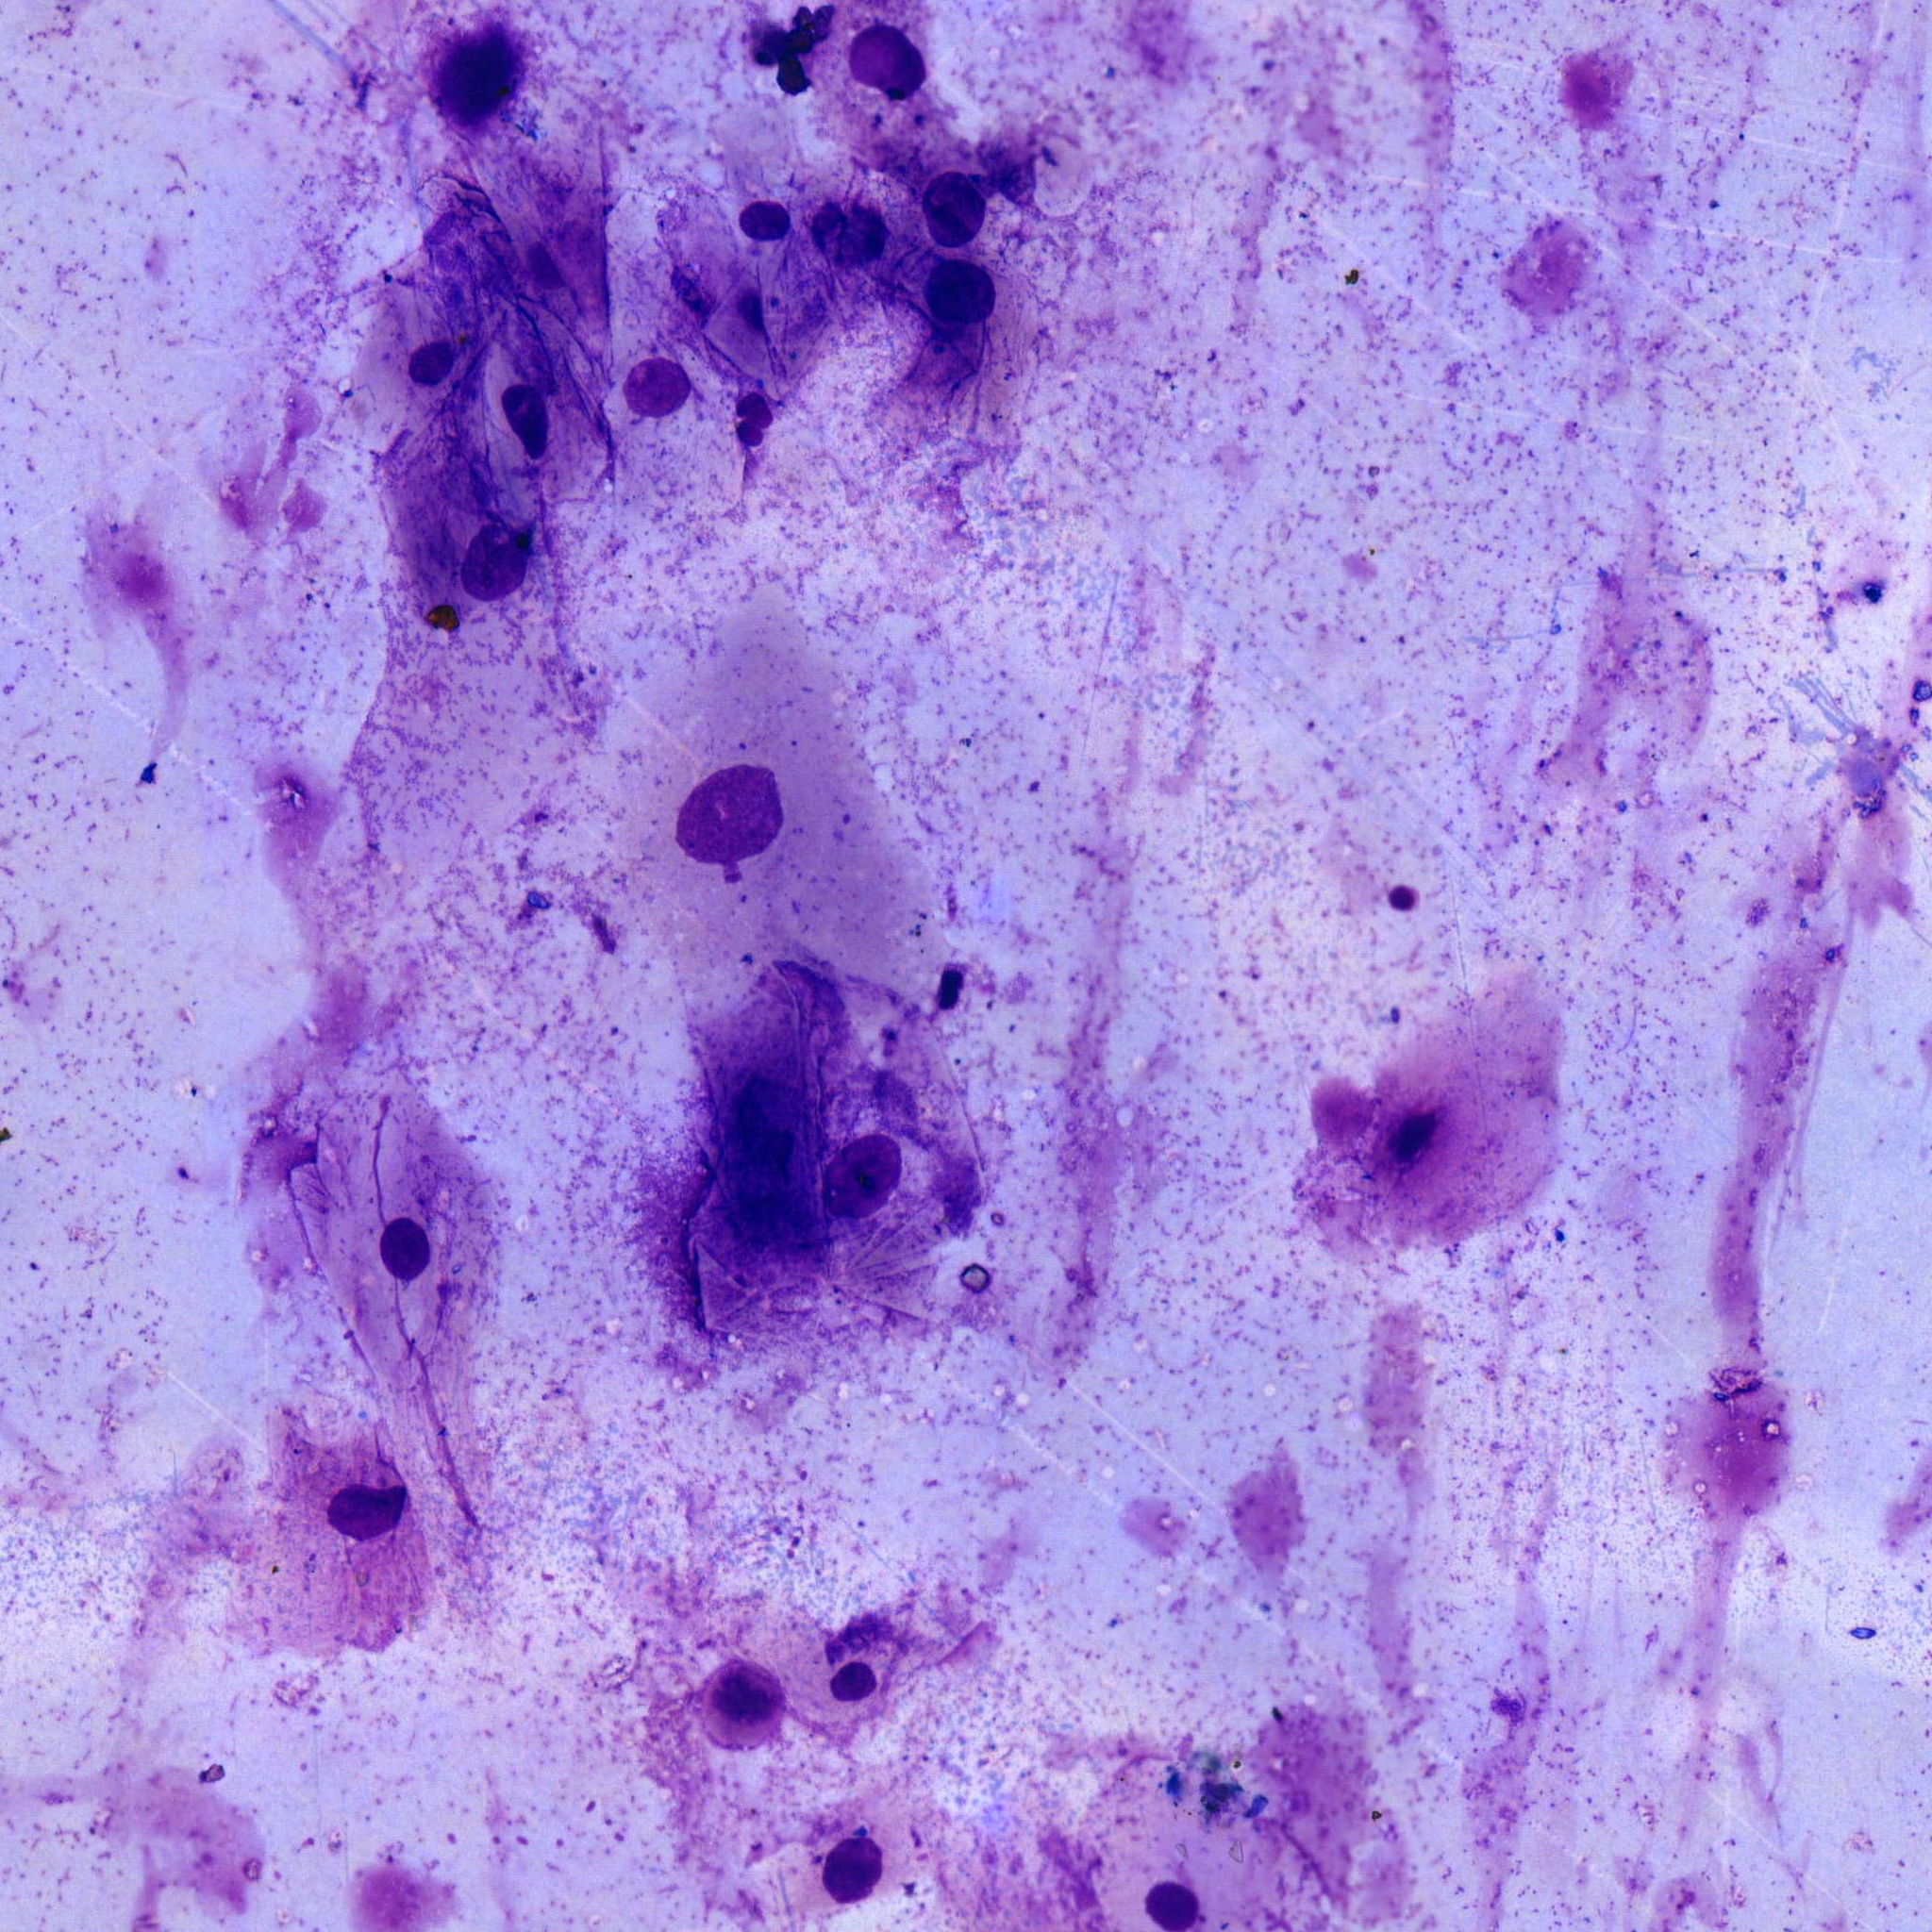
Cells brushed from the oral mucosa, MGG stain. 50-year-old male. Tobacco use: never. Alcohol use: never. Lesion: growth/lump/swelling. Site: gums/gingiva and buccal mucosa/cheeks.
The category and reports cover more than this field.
The sample was graded category IV on a scale from I to IV: malignant cells with marked atypia.
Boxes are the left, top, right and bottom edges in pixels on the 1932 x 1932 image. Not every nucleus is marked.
Nuclei: left=851, top=25, right=924, bottom=98; left=925, top=171, right=984, bottom=245; left=741, top=201, right=791, bottom=240; left=812, top=203, right=887, bottom=266; left=925, top=262, right=994, bottom=323; left=411, top=343, right=452, bottom=383; left=625, top=358, right=687, bottom=414; left=503, top=382, right=548, bottom=458; left=463, top=527, right=527, bottom=599; left=676, top=765, right=782, bottom=864; left=1390, top=1115, right=1435, bottom=1157; left=824, top=1136, right=900, bottom=1221; left=380, top=1219, right=429, bottom=1285; left=326, top=1484, right=406, bottom=1541; left=829, top=1662, right=875, bottom=1701; left=823, top=1837, right=882, bottom=1903; left=1144, top=1881, right=1199, bottom=1931
First report, for the patient: Squamous cell carcinoma.
Second report, for this slide: Atypical cells; SCC.